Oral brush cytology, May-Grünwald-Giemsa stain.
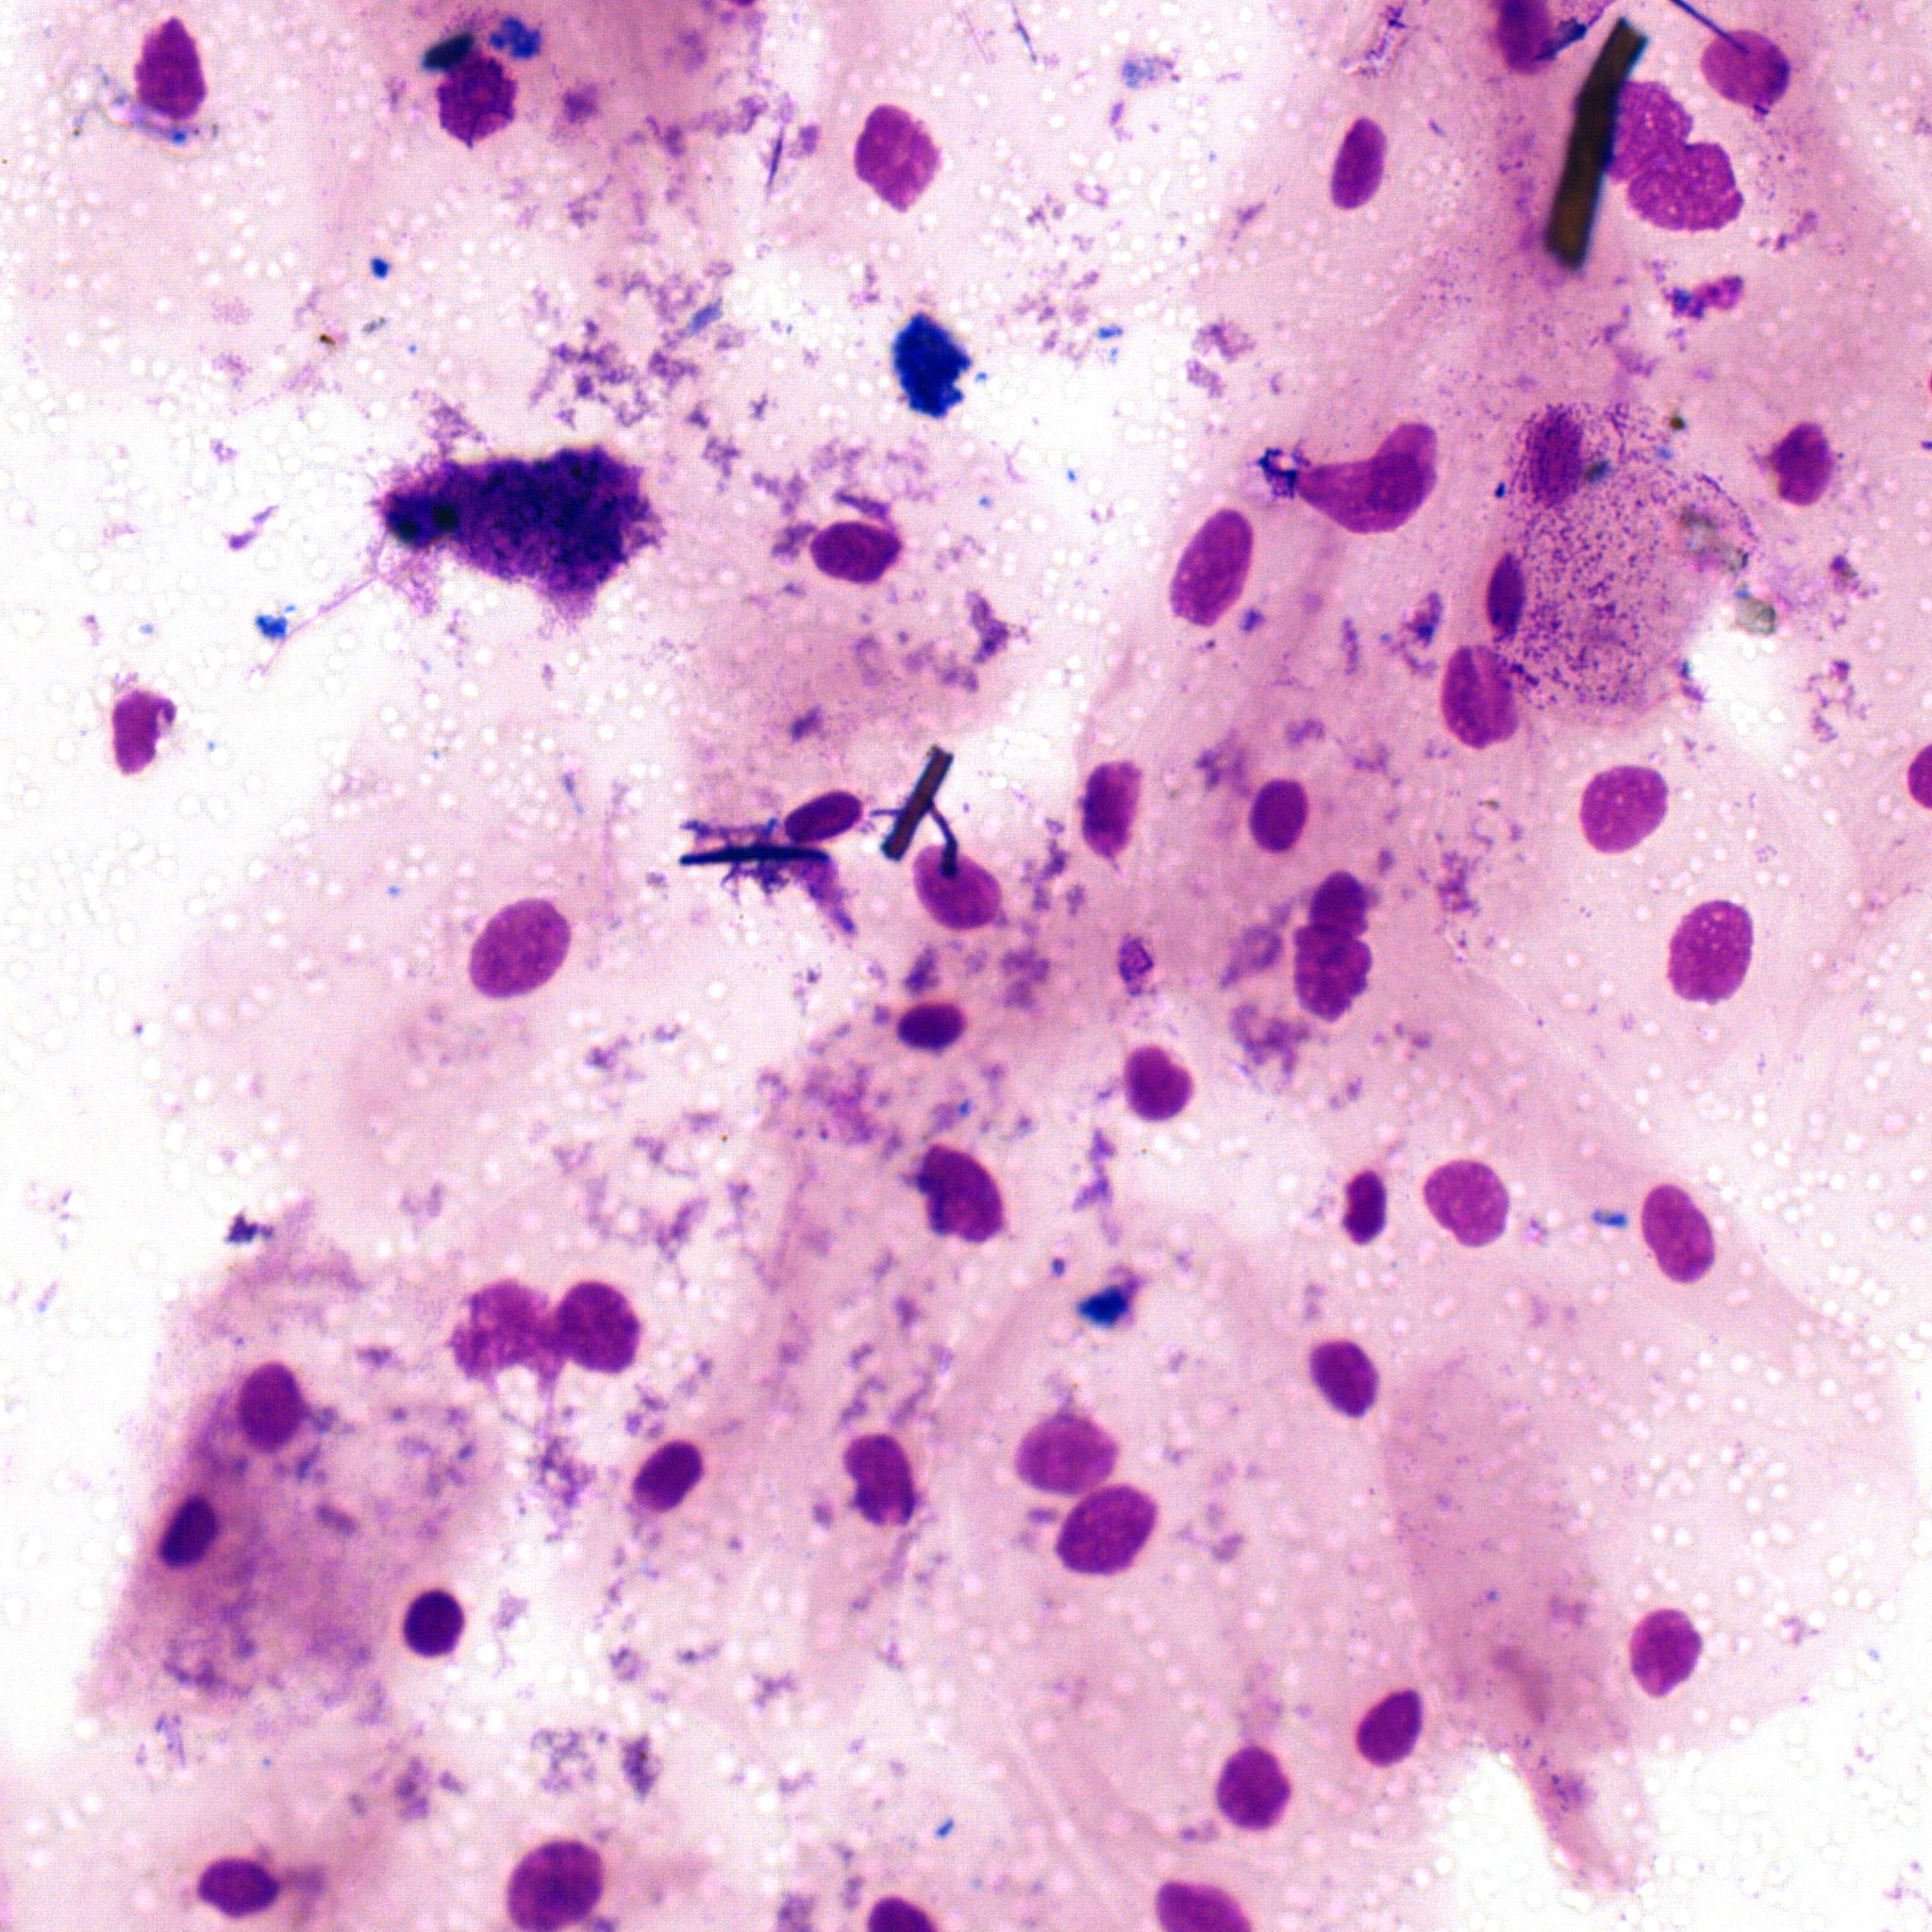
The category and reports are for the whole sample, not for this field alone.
Cytological category of the sample: I of IV, normal or benign squamous epithelial cells, no cytological atypia.
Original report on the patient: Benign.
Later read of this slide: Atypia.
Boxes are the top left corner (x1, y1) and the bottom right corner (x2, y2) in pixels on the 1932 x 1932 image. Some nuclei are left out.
Nuclei: x1=133, y1=18, x2=207, y2=117; x1=1704, y1=35, x2=1789, y2=104; x1=435, y1=58, x2=509, y2=139; x1=856, y1=108, x2=935, y2=208; x1=1330, y1=117, x2=1387, y2=208; x1=1630, y1=140, x2=1739, y2=230; x1=1762, y1=422, x2=1836, y2=506; x1=1305, y1=458, x2=1423, y2=532; x1=808, y1=520, x2=902, y2=584; x1=1170, y1=508, x2=1253, y2=625; x1=1441, y1=645, x2=1518, y2=748; x1=1579, y1=765, x2=1667, y2=853; x1=1079, y1=760, x2=1141, y2=863; x1=1249, y1=778, x2=1308, y2=852; x1=912, y1=845, x2=1004, y2=929; x1=468, y1=898, x2=570, y2=997; x1=1667, y1=900, x2=1753, y2=1003; x1=896, y1=1001, x2=966, y2=1051; x1=1123, y1=1045, x2=1194, y2=1121; x1=915, y1=1143, x2=1004, y2=1242; x1=1423, y1=1158, x2=1508, y2=1246; x1=1641, y1=1184, x2=1714, y2=1282; x1=552, y1=1281, x2=640, y2=1372; x1=1308, y1=1339, x2=1378, y2=1417; x1=236, y1=1361, x2=309, y2=1450; x1=1015, y1=1408, x2=1118, y2=1493; x1=631, y1=1441, x2=704, y2=1512; x1=842, y1=1434, x2=919, y2=1524; x1=1056, y1=1485, x2=1157, y2=1574; x1=157, y1=1494, x2=218, y2=1566; x1=405, y1=1596, x2=460, y2=1656; x1=1628, y1=1608, x2=1703, y2=1696; x1=1355, y1=1689, x2=1423, y2=1766; x1=1215, y1=1744, x2=1291, y2=1830; x1=507, y1=1839, x2=604, y2=1931; x1=196, y1=1857, x2=279, y2=1918; x1=1155, y1=1880, x2=1252, y2=1931; x1=866, y1=1895, x2=939, y2=1931